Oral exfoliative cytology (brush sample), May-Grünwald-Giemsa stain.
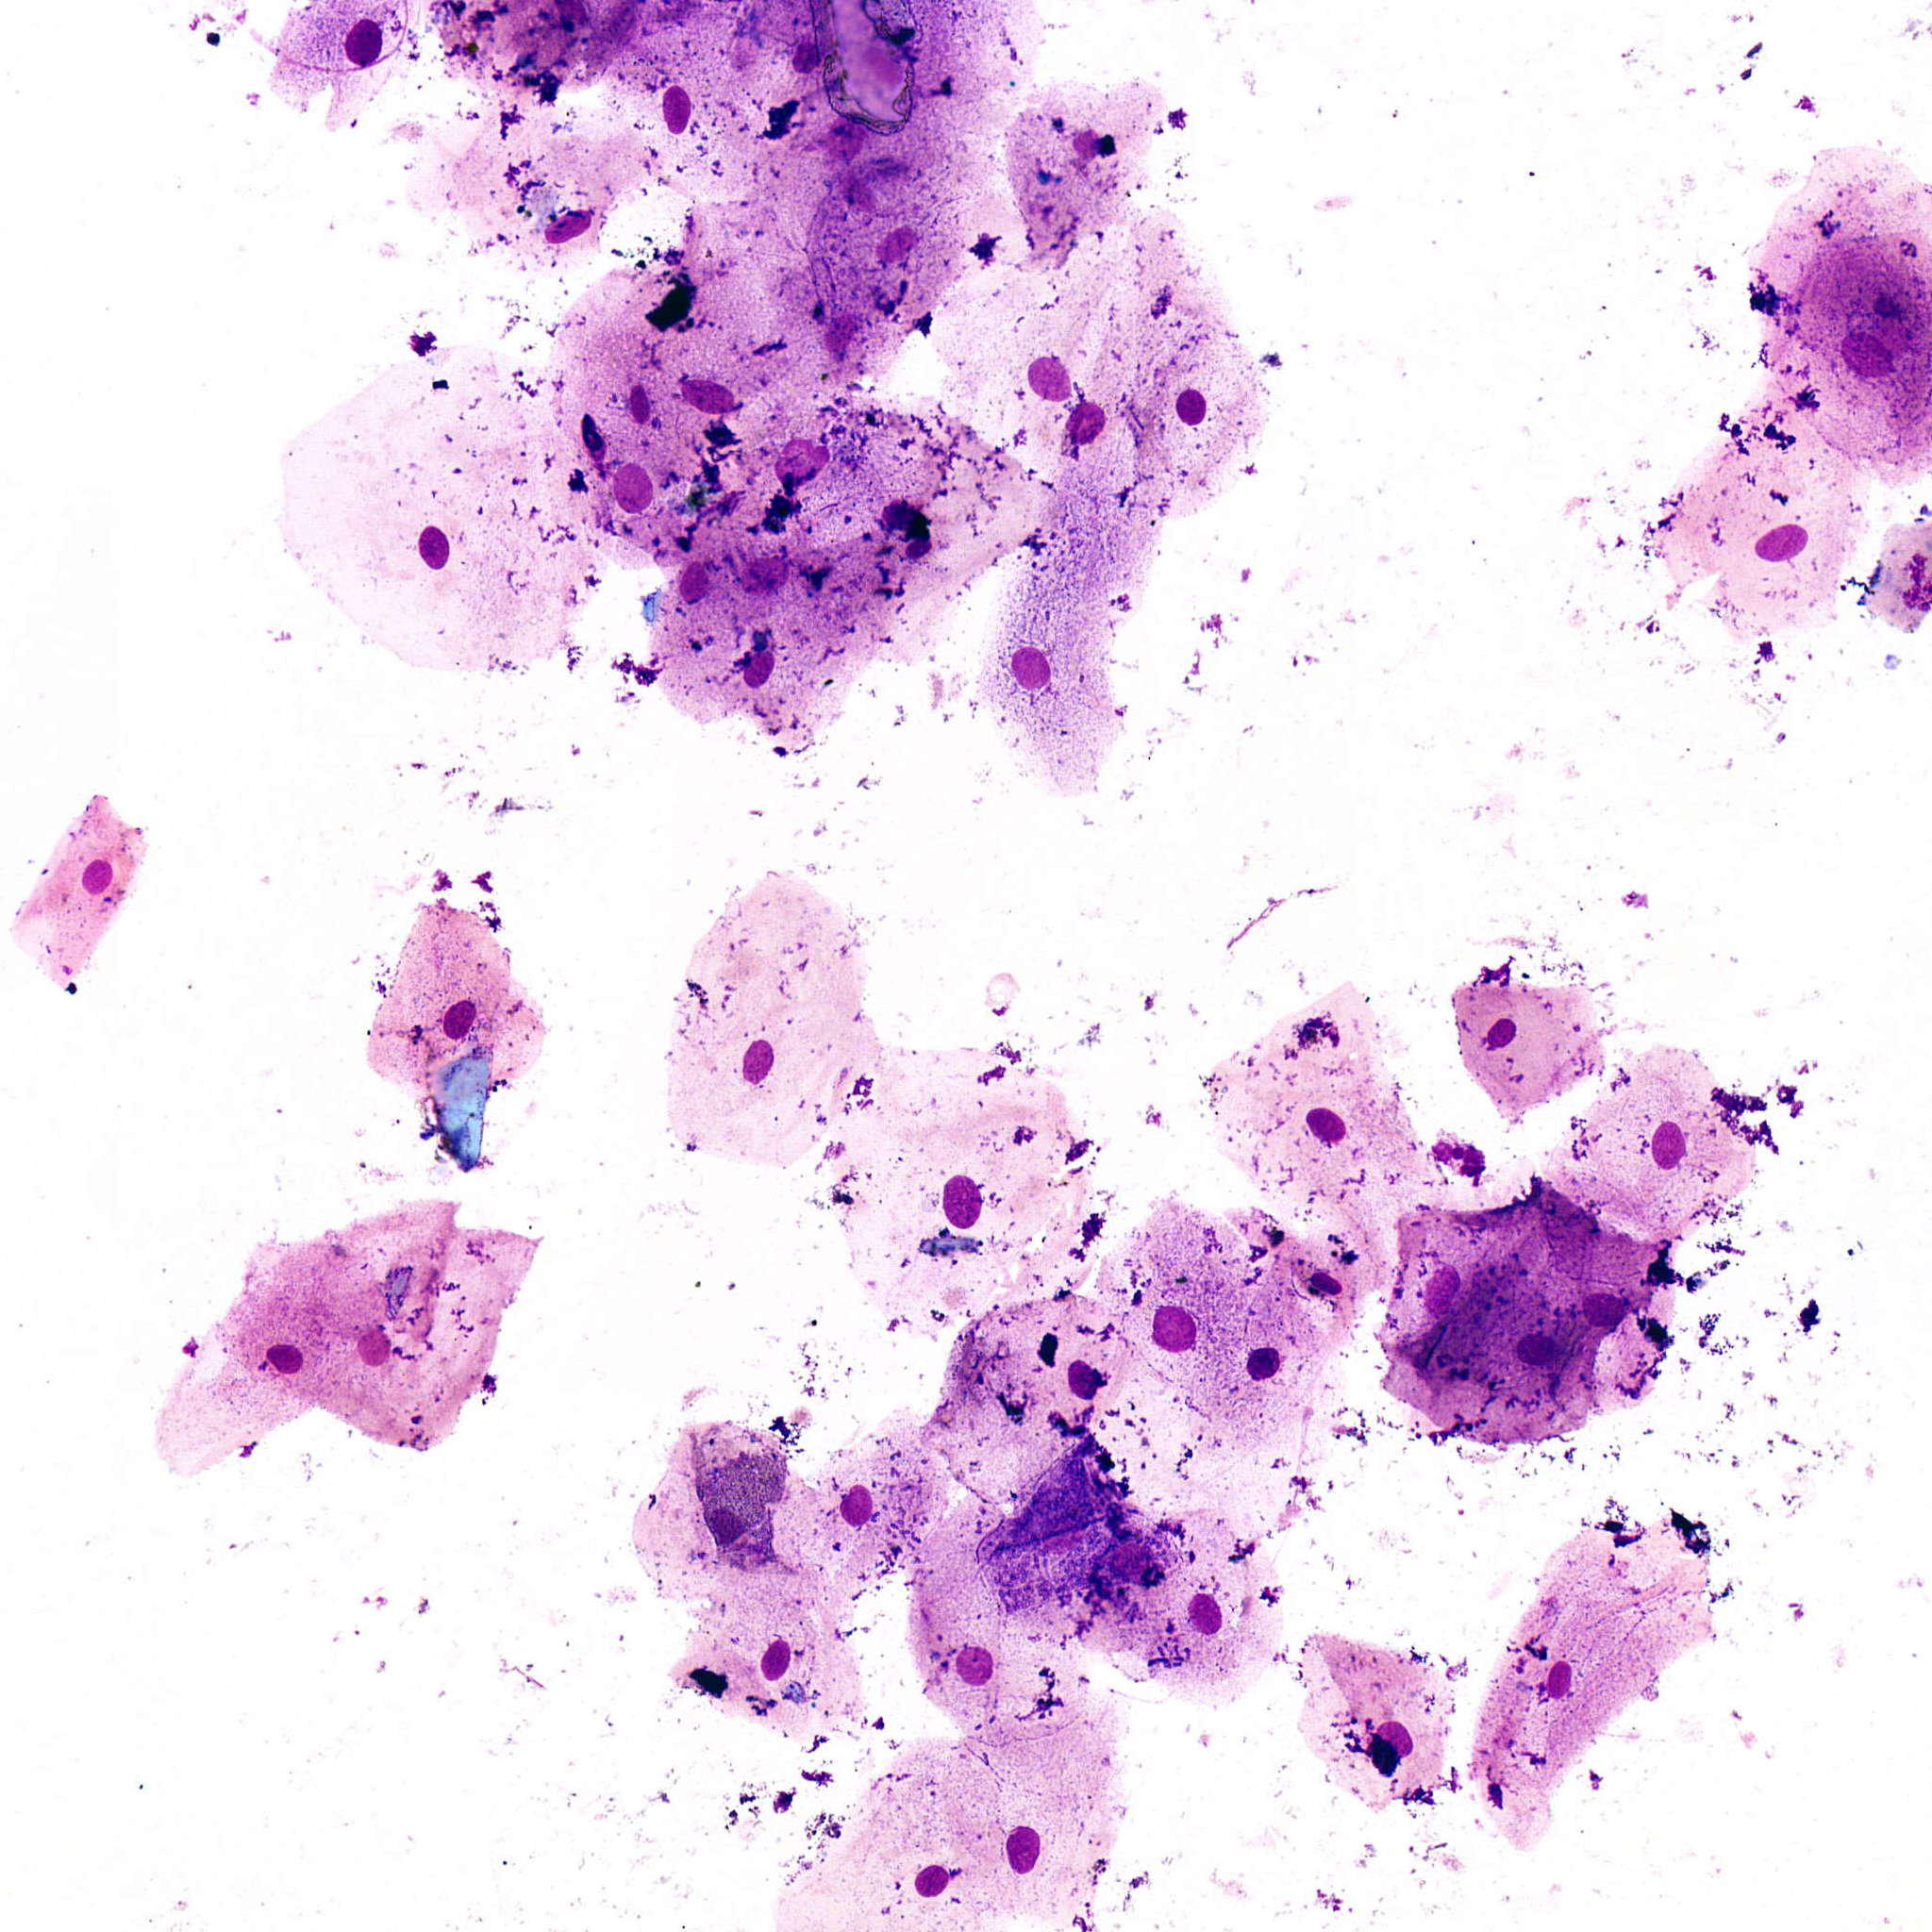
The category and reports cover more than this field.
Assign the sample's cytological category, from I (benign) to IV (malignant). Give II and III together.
Category I: benign squamous cells without atypia.
Patient's initial cytology report: Normal.
Review of this slide: NILM.
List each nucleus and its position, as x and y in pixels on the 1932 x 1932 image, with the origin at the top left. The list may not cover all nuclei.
Nuclei: x=363, y=43; x=804, y=53; x=676, y=109; x=842, y=139; x=1086, y=145; x=568, y=226; x=897, y=245; x=1867, y=354; x=1049, y=378; x=708, y=396; x=639, y=404; x=1191, y=407; x=1084, y=423; x=801, y=461; x=632, y=488; x=1781, y=542; x=433, y=547; x=764, y=575; x=693, y=582; x=758, y=667; x=1030, y=667; x=97, y=876; x=458, y=1019; x=1500, y=1033; x=758, y=1061; x=1325, y=1126; x=1668, y=1145; x=962, y=1201; x=1324, y=1282; x=1604, y=1309; x=1174, y=1328; x=373, y=1346; x=1538, y=1350; x=284, y=1359; x=1263, y=1363; x=1082, y=1379; x=855, y=1505; x=1204, y=1613; x=775, y=1659; x=974, y=1663; x=1558, y=1680; x=1392, y=1738; x=1022, y=1849; x=932, y=1880